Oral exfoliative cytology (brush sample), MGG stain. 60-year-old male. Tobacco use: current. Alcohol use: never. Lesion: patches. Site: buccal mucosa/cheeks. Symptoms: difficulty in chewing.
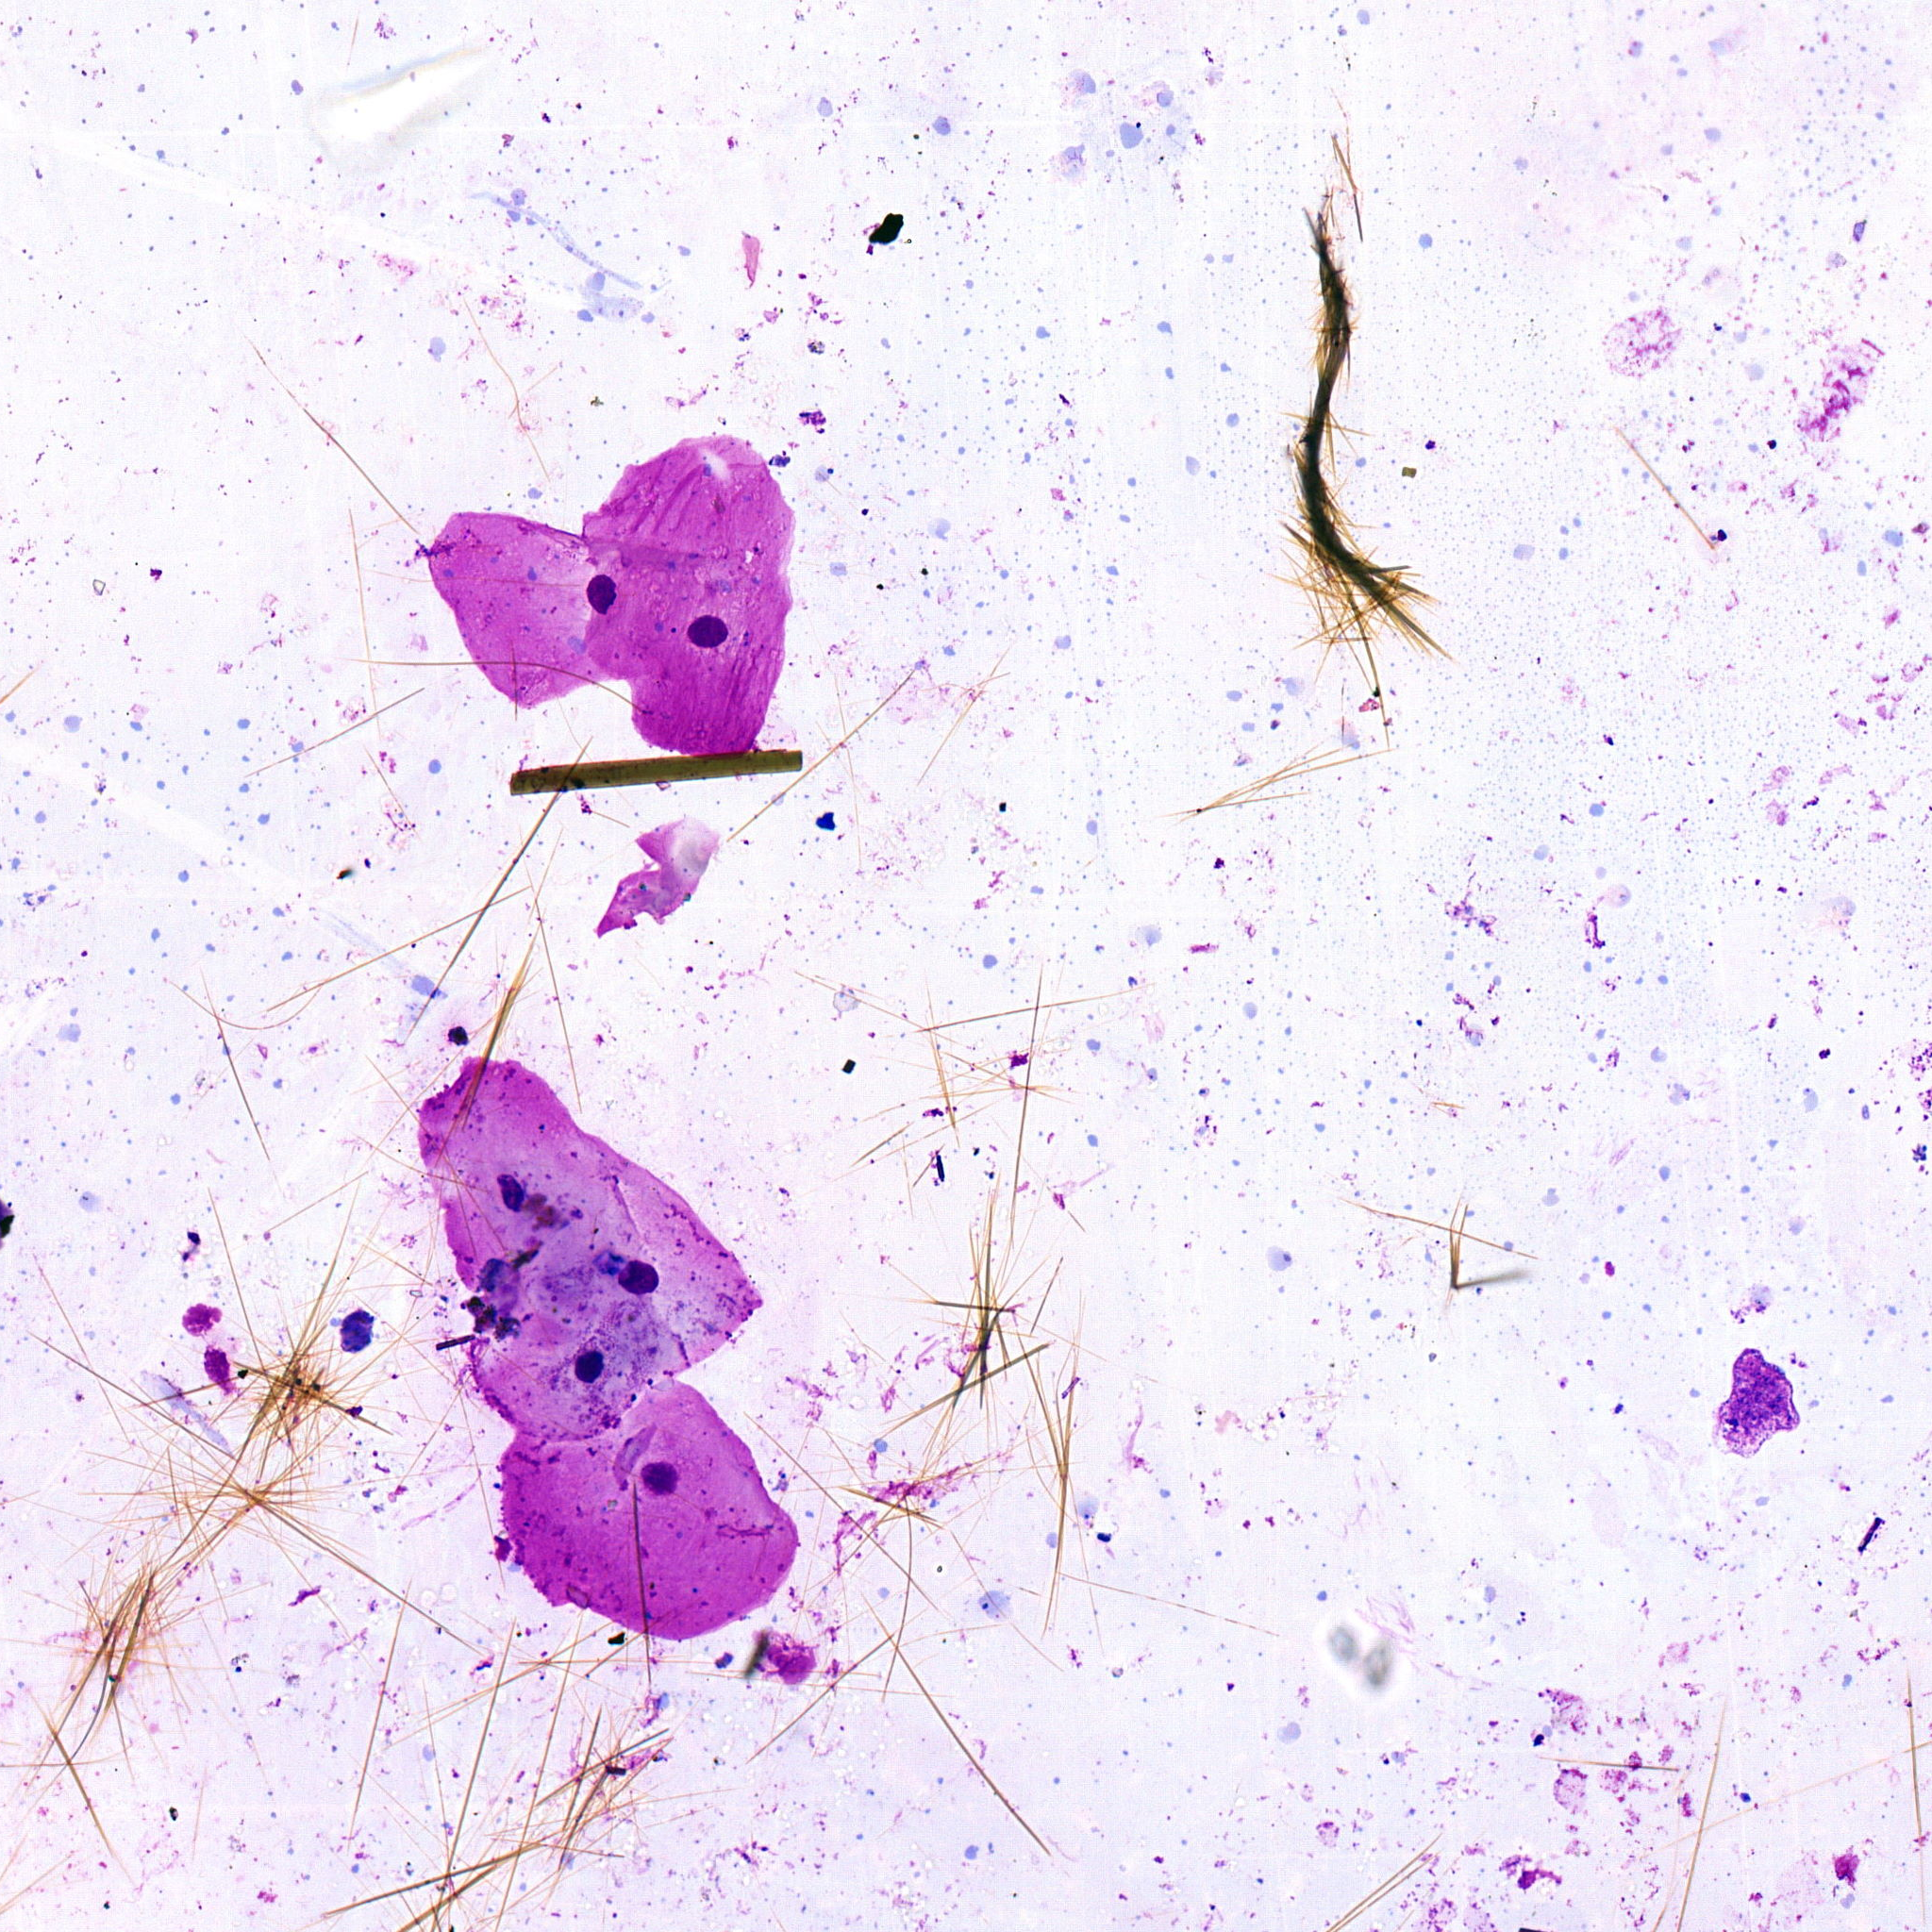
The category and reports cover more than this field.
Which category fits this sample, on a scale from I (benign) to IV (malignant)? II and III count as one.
Category I: benign squamous cells without atypia.
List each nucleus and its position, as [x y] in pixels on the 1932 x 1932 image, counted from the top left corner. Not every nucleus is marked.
Nuclei: [601 594]; [707 632]; [510 1192]; [639 1278]; [589 1367]; [661 1479]
First report, for the patient: Normal.
Second report, for this slide: NILM.